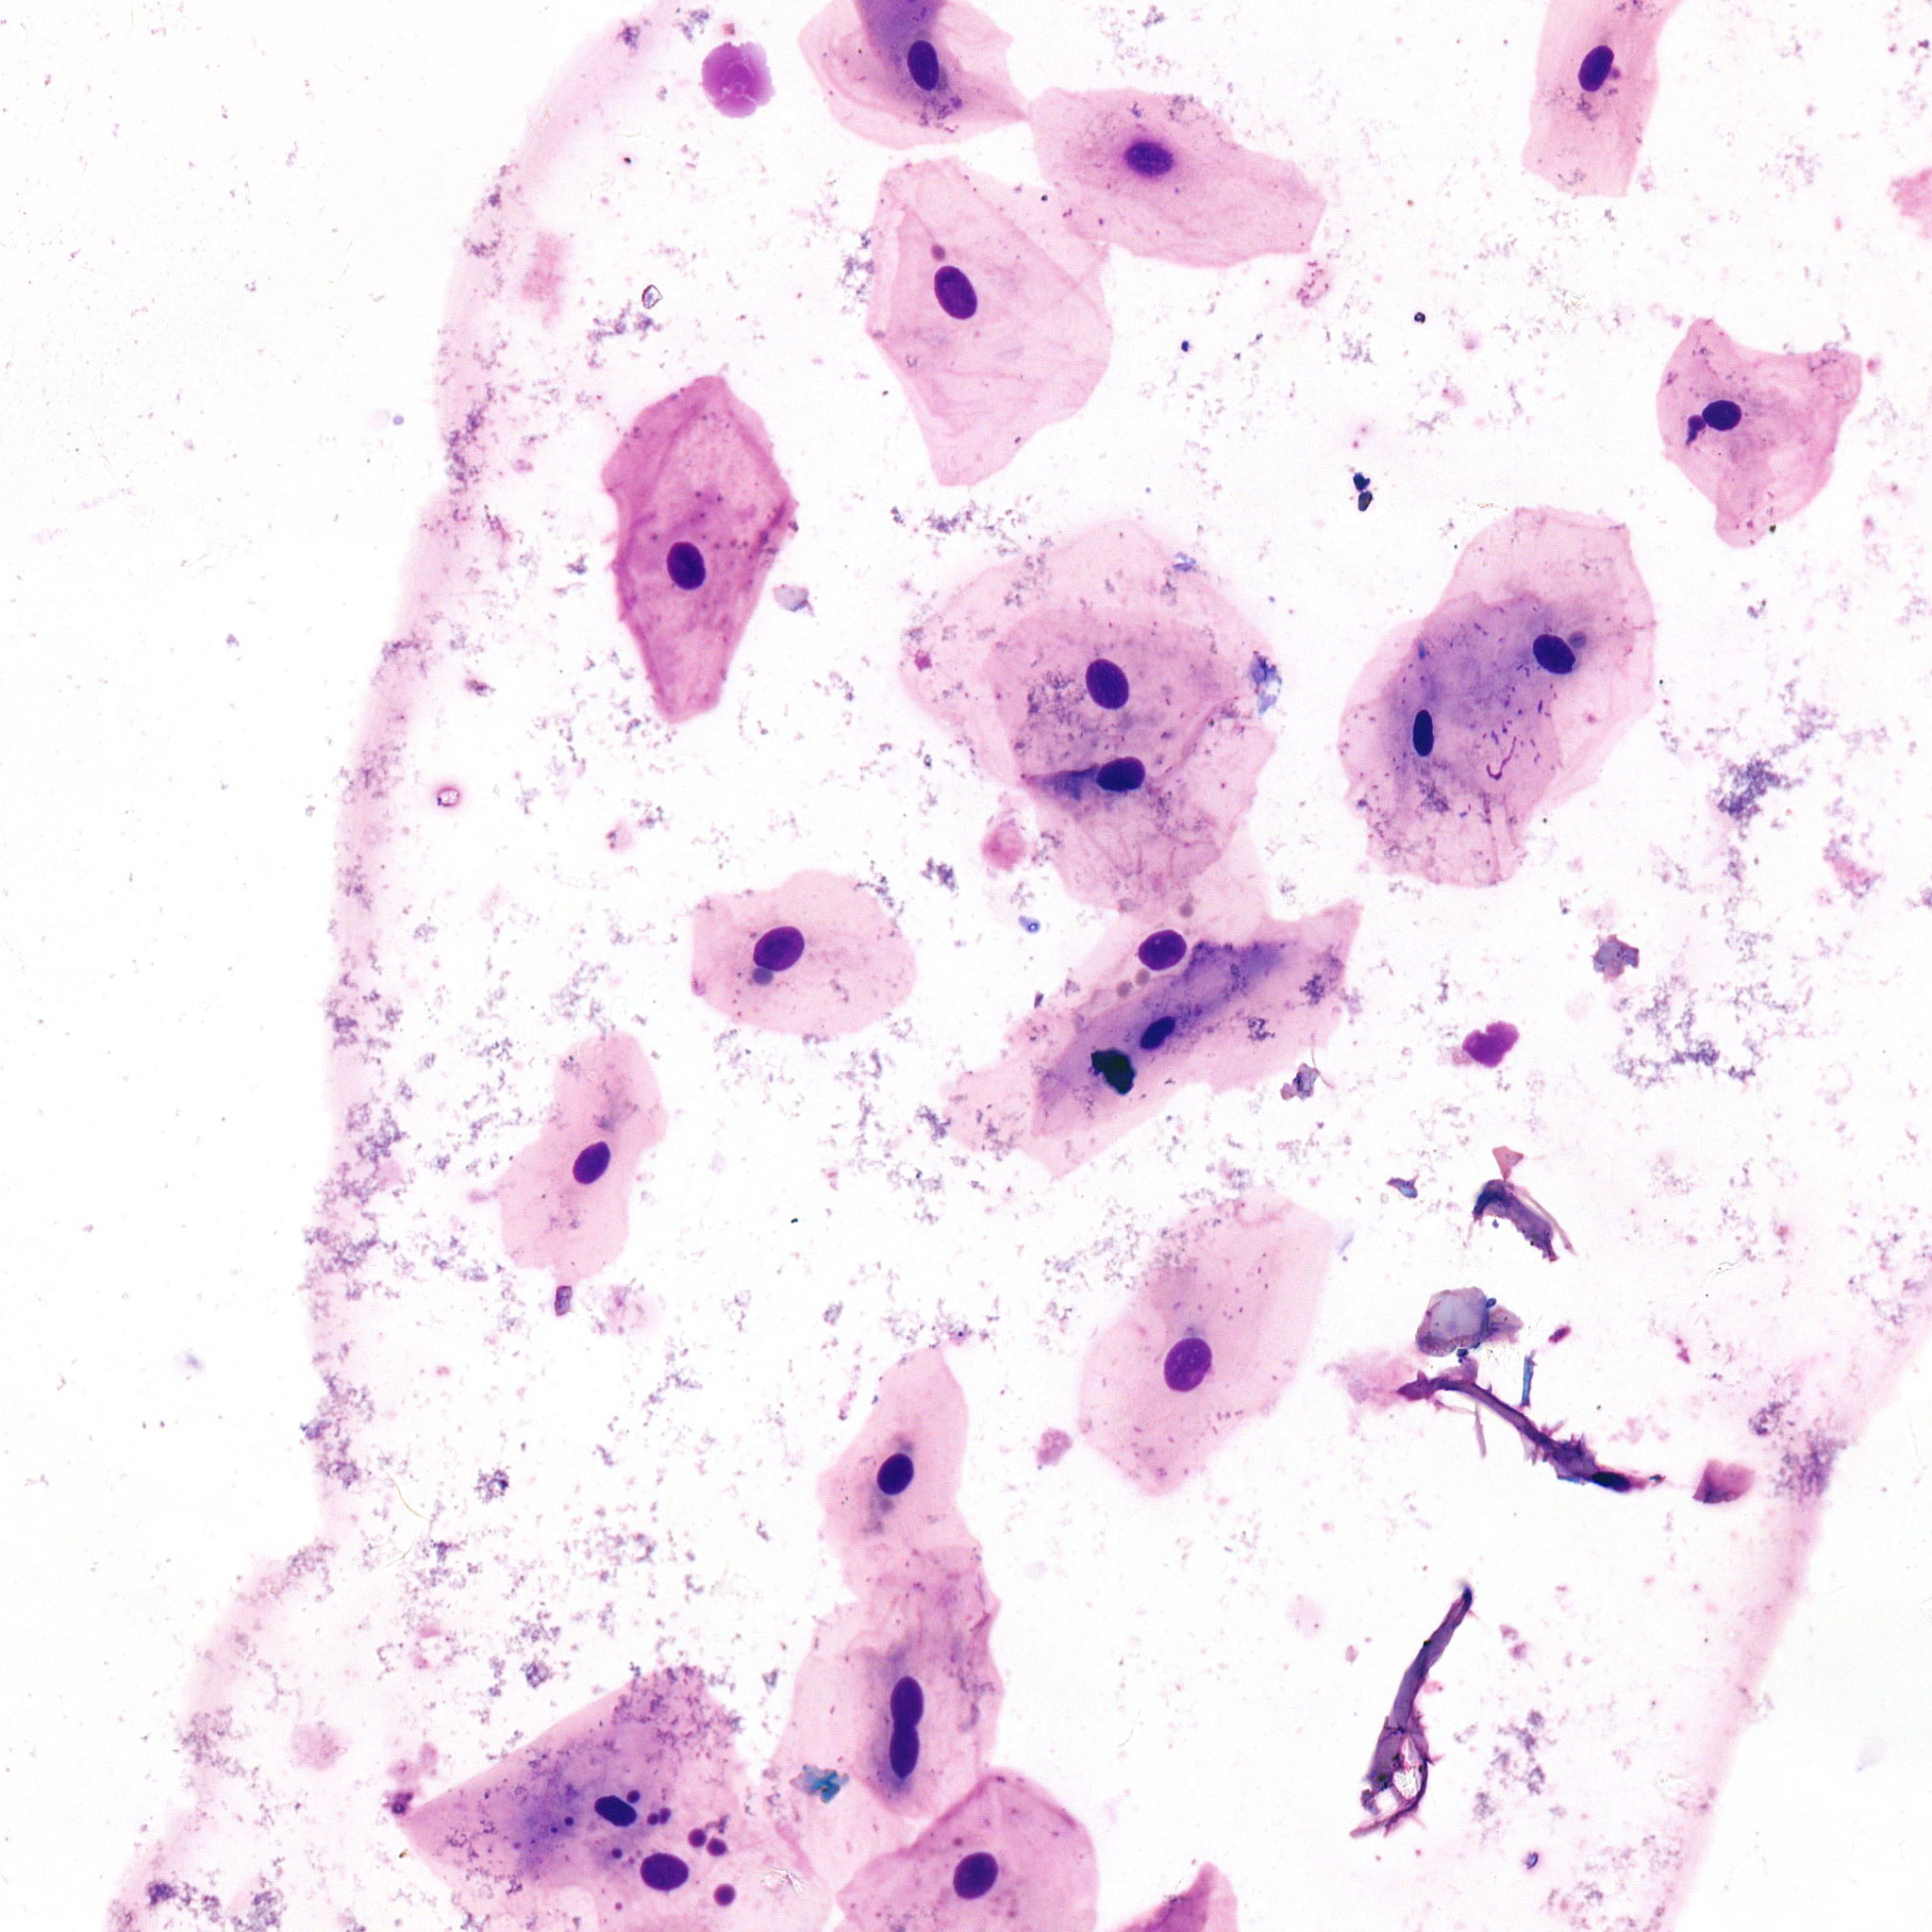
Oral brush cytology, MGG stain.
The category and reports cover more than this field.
Cytological category of the sample: I of IV, benign squamous cells without atypia.
Original report on the patient: Normal.
Later read of this slide: Normal.
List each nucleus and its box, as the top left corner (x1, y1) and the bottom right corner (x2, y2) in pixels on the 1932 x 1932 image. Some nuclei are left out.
Nuclei: x1=908, y1=40, x2=939, y2=91; x1=1577, y1=44, x2=1613, y2=93; x1=1125, y1=141, x2=1174, y2=177; x1=933, y1=264, x2=978, y2=321; x1=1702, y1=399, x2=1743, y2=432; x1=668, y1=541, x2=707, y2=591; x1=1531, y1=634, x2=1576, y2=675; x1=1085, y1=659, x2=1130, y2=710; x1=1412, y1=709, x2=1435, y2=757; x1=1096, y1=757, x2=1145, y2=791; x1=752, y1=926, x2=805, y2=972; x1=1138, y1=930, x2=1188, y2=972; x1=1139, y1=1016, x2=1175, y2=1051; x1=572, y1=1141, x2=608, y2=1186; x1=1163, y1=1338, x2=1212, y2=1393; x1=876, y1=1453, x2=914, y2=1495; x1=891, y1=1674, x2=924, y2=1725; x1=889, y1=1725, x2=920, y2=1779; x1=594, y1=1796, x2=636, y2=1827; x1=640, y1=1853, x2=689, y2=1893; x1=954, y1=1852, x2=998, y2=1901